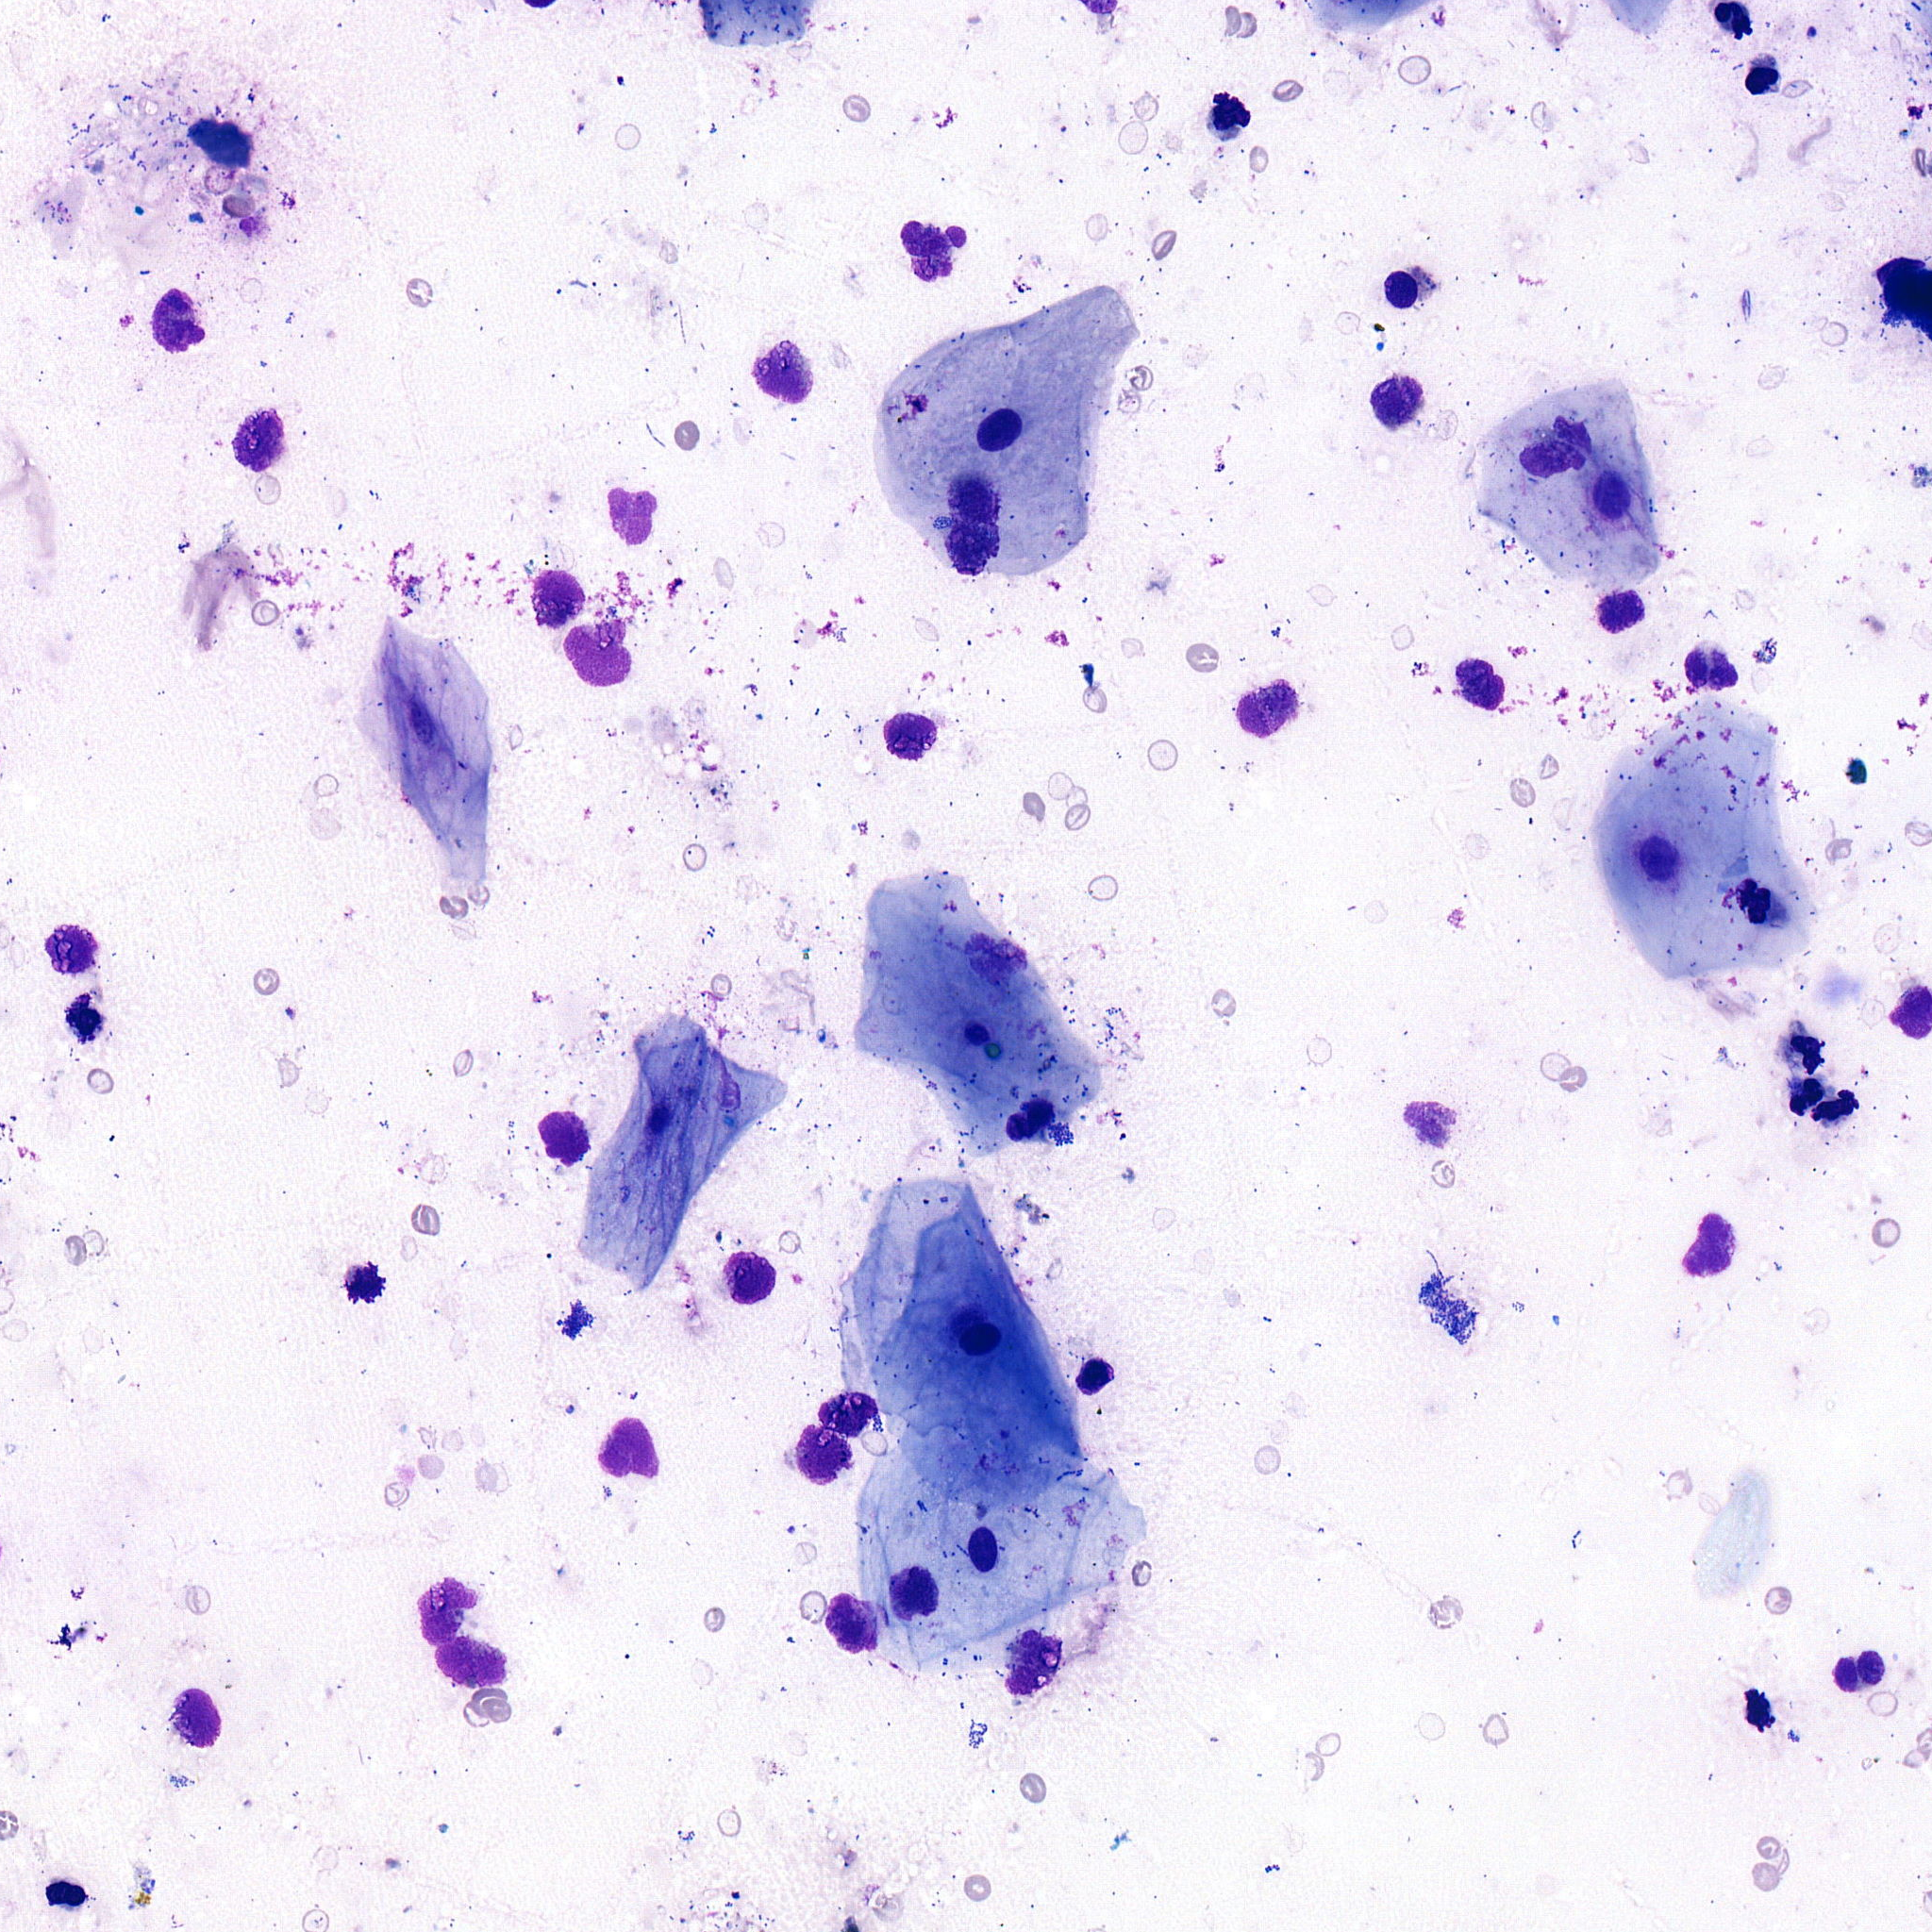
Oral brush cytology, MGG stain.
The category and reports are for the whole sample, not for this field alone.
The sample was graded category I on a scale from I to IV: benign squamous cells without atypia.
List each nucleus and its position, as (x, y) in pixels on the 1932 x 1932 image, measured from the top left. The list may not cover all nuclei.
Nuclei: (999, 430); (1613, 495); (423, 722); (1659, 861); (978, 1034); (658, 1119); (980, 1341); (983, 1549)
Patient's initial cytology report: Absence of atypical or abnormal cells.
Review of this slide: NILM.